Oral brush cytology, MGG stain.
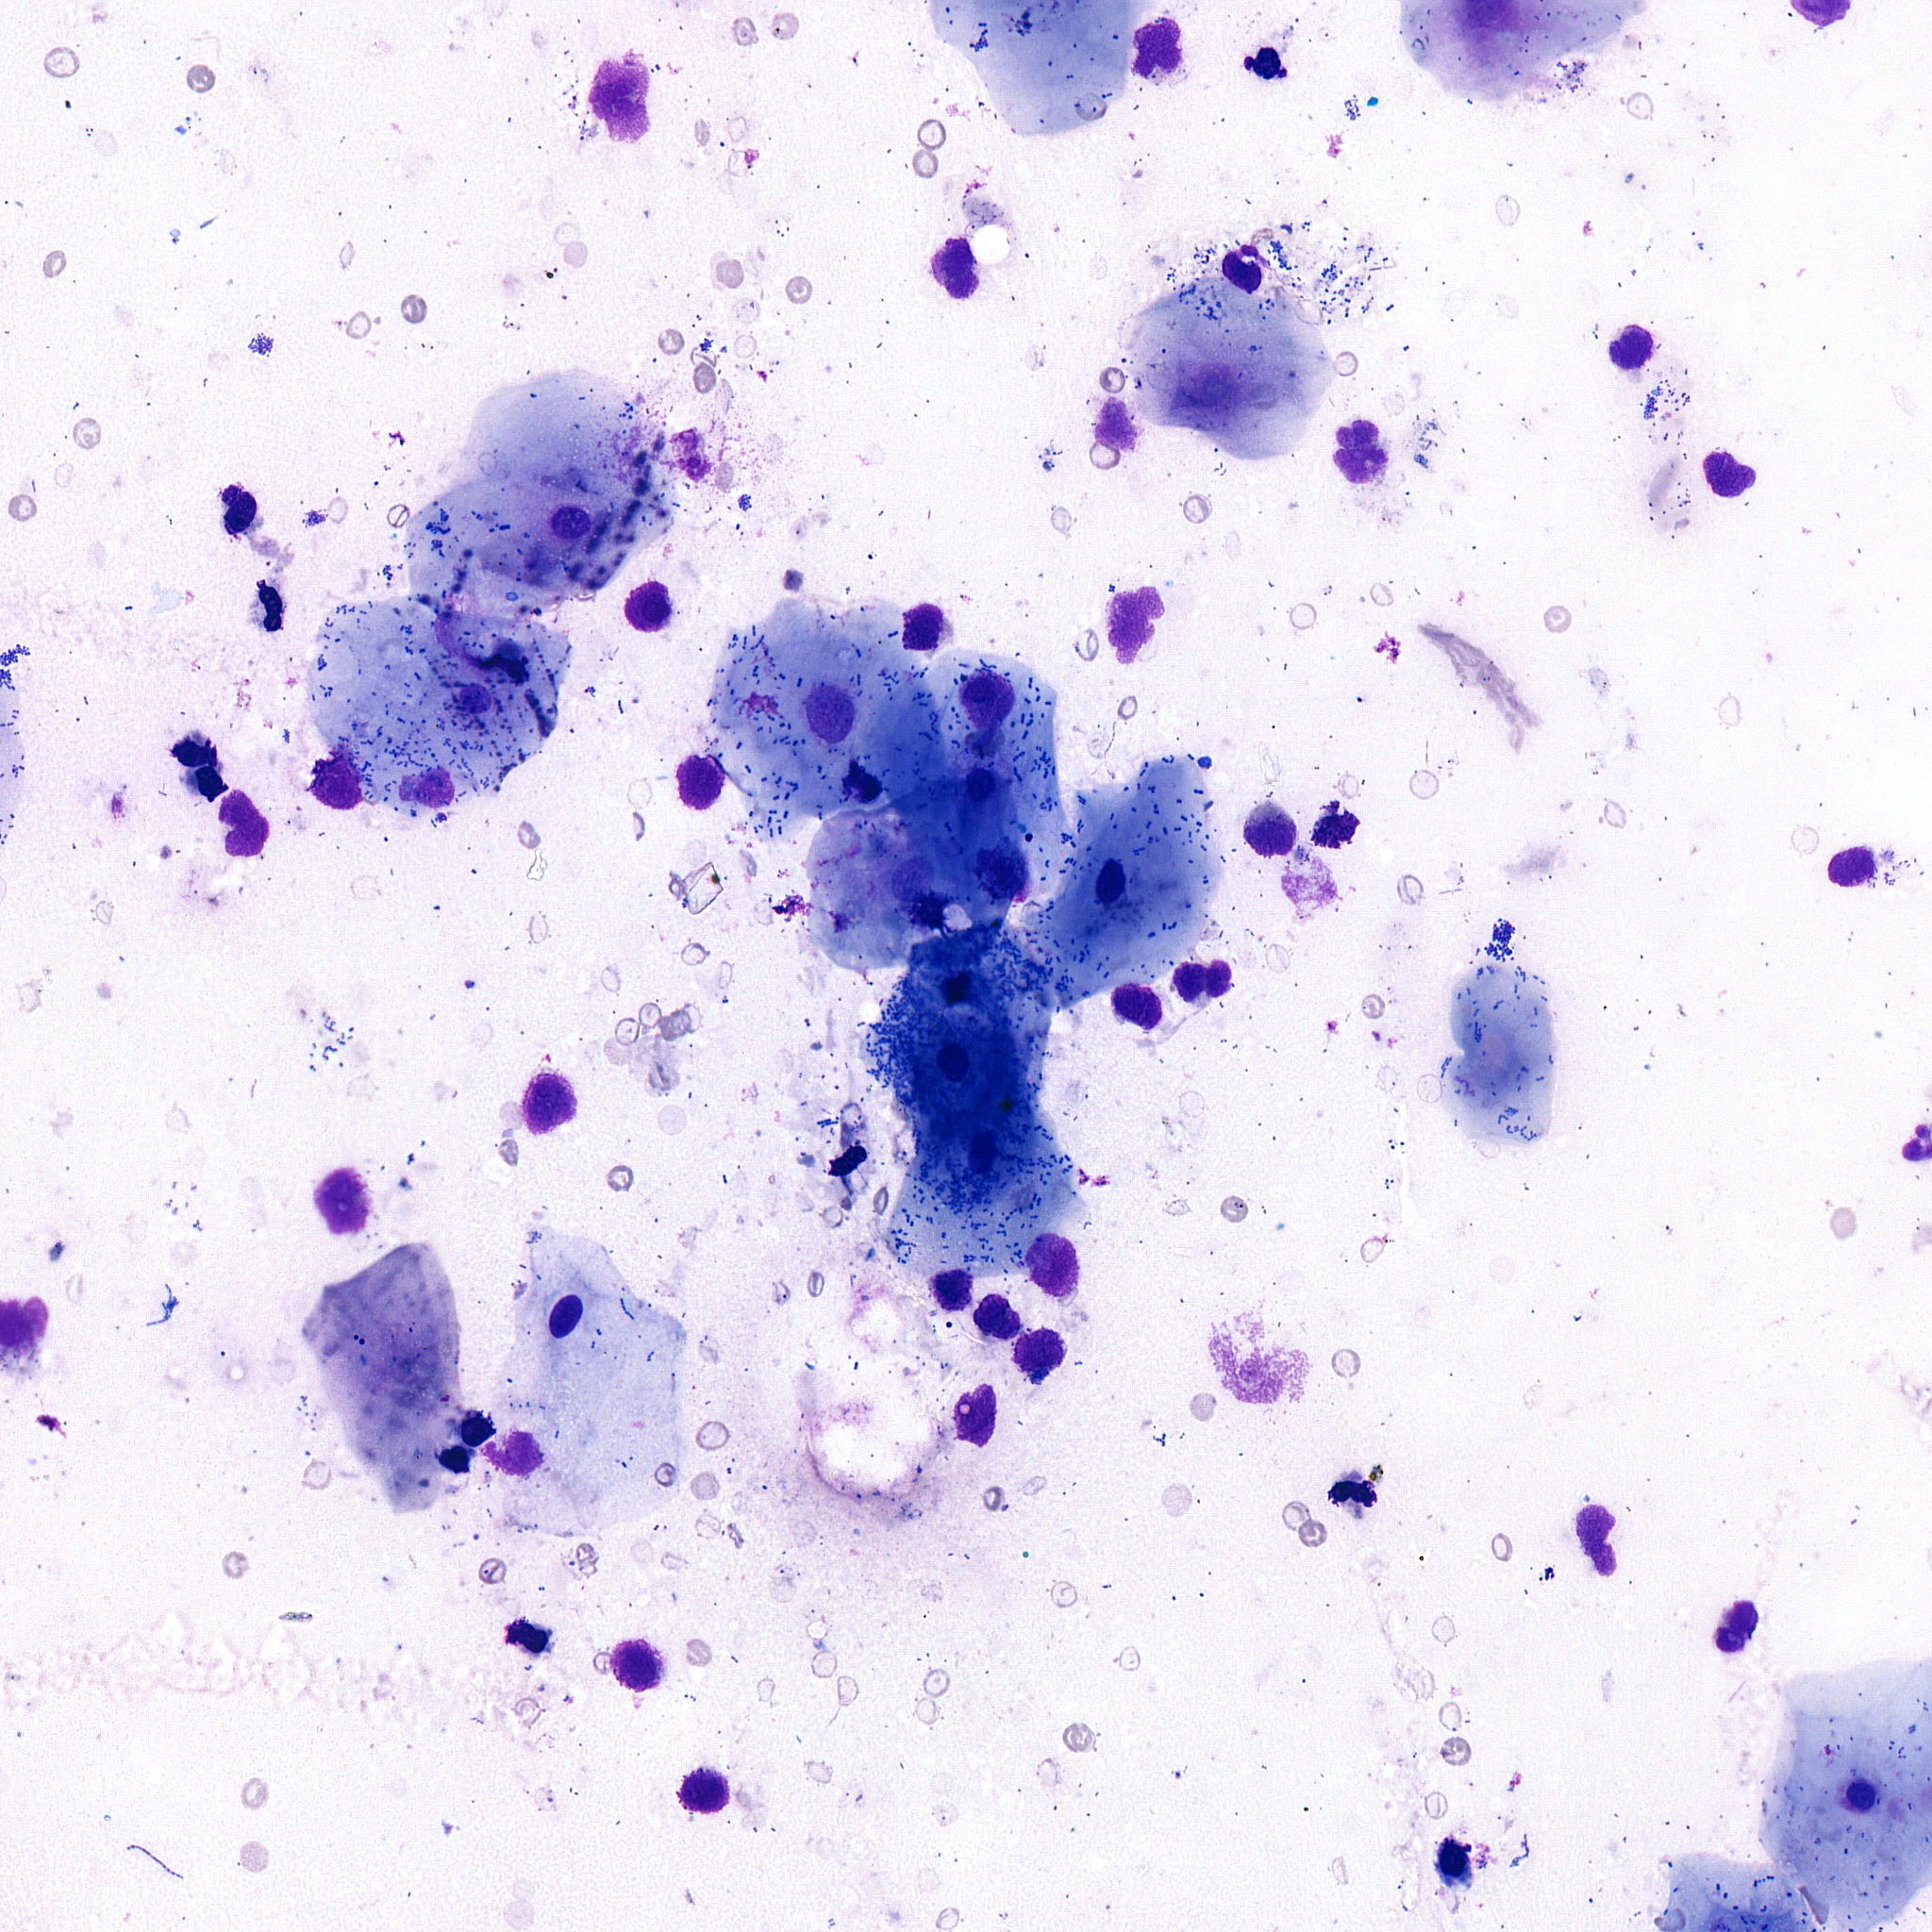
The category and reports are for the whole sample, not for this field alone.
The sample was graded category I on a scale from I to IV: benign squamous cells without atypia.
Patient's initial cytology report: Absence of atypical or abnormal cells.
Review of this slide: NILM.
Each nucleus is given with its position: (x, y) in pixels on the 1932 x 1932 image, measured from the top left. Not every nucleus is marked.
Nuclei: (571, 523); (475, 699); (831, 716); (914, 878); (1111, 881); (952, 1060); (566, 1316); (1862, 1796)